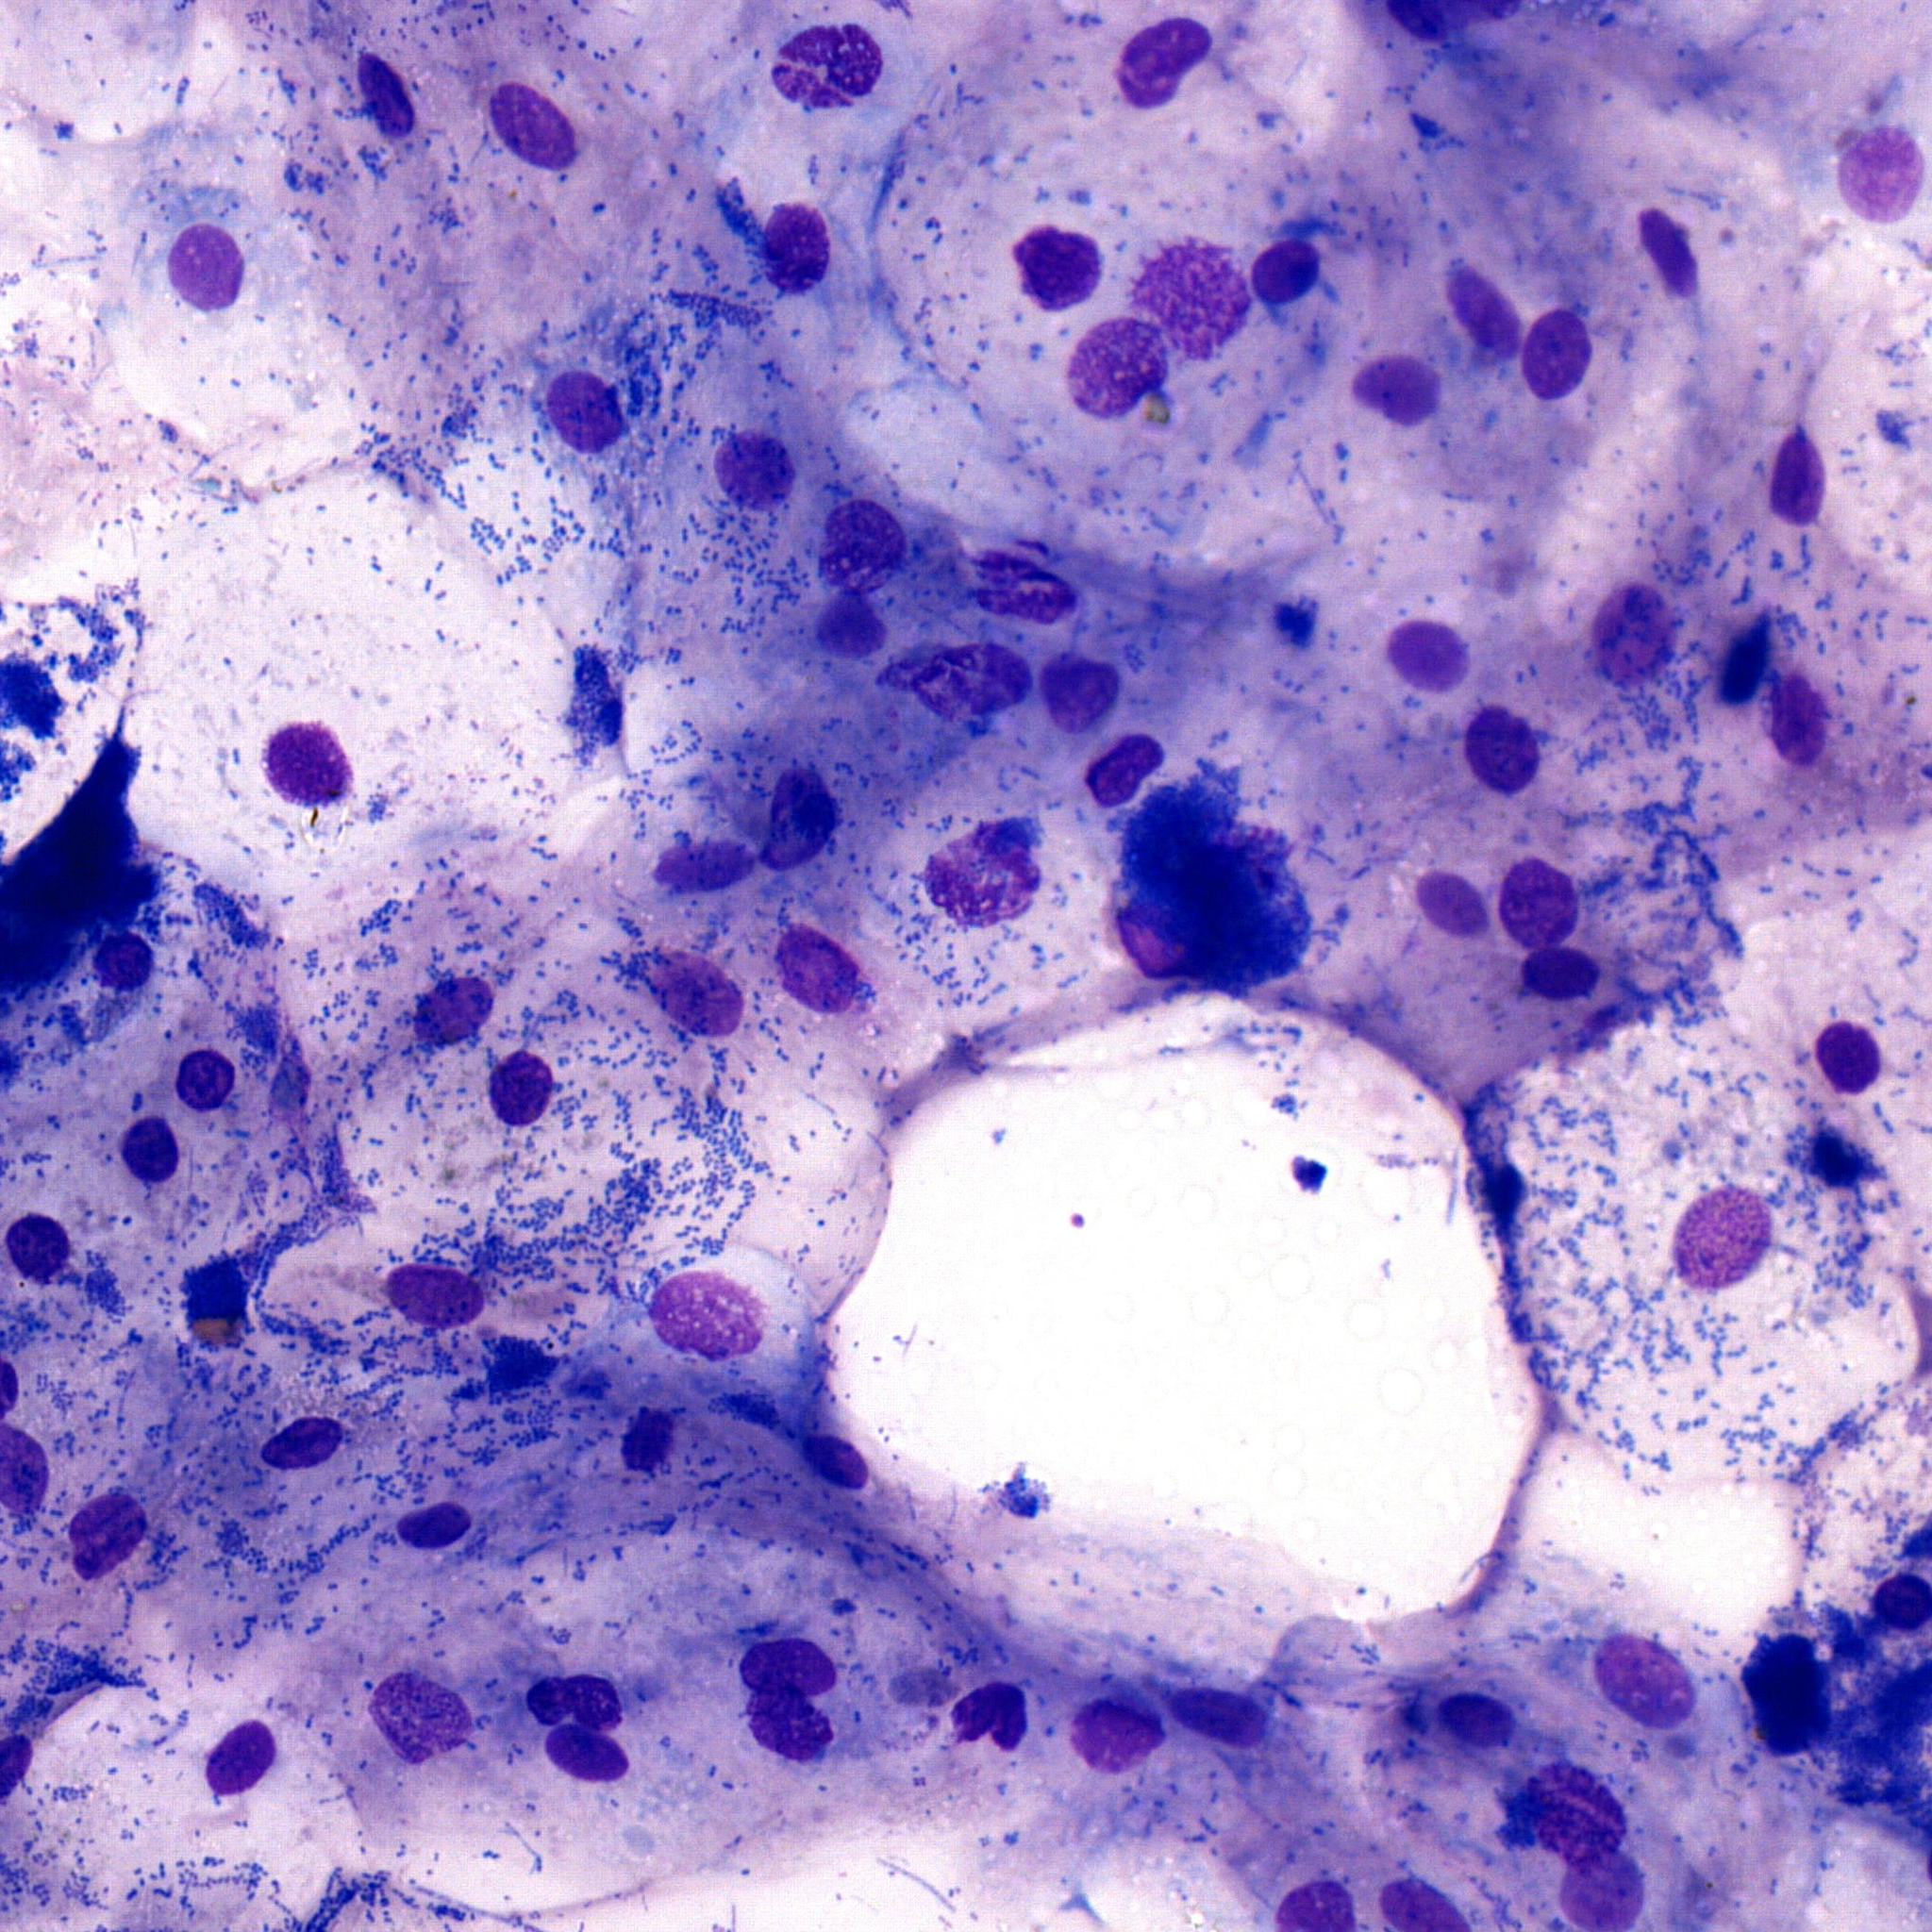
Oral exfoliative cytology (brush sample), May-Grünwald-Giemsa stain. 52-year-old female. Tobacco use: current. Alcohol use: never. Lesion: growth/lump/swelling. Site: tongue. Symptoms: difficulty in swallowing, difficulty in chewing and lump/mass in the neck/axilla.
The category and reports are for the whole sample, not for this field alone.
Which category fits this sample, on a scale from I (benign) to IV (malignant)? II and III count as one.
Category I: normal or benign squamous epithelial cells, no cytological atypia.
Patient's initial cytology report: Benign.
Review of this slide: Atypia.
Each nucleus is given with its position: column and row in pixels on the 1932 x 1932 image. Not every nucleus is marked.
Nuclei: column 1416, row 21; column 1163, row 64; column 825, row 67; column 387, row 94; column 533, row 125; column 1880, row 174; column 796, row 248; column 1668, row 252; column 206, row 267; column 1057, row 268; column 1285, row 272; column 1483, row 312; column 1557, row 354; column 1117, row 367; column 1395, row 390; column 586, row 412; column 754, row 470; column 1798, row 478; column 862, row 544; column 850, row 625; column 1635, row 634; column 1427, row 655; column 1080, row 692; column 1799, row 718; column 1502, row 749; column 308, row 764; column 1124, row 773; column 1452, row 903; column 1538, row 903; column 123, row 961; column 824, row 968; column 1560, row 974; column 696, row 993; column 454, row 1011; column 1847, row 1057; column 205, row 1080; column 522, row 1087; column 150, row 1150; column 1721, row 1237; column 38, row 1249; column 434, row 1297; column 708, row 1313; column 523, row 1365; column 9, row 1387; column 648, row 1440; column 302, row 1442; column 836, row 1461; column 24, row 1469; column 433, row 1524; column 107, row 1535; column 787, row 1666; column 1644, row 1681; column 591, row 1703; column 421, row 1715; column 1216, row 1718; column 1476, row 1720; column 789, row 1722; column 587, row 1752; column 241, row 1759; column 16, row 1767; column 1601, row 1891; column 1425, row 1904; column 1316, row 1906